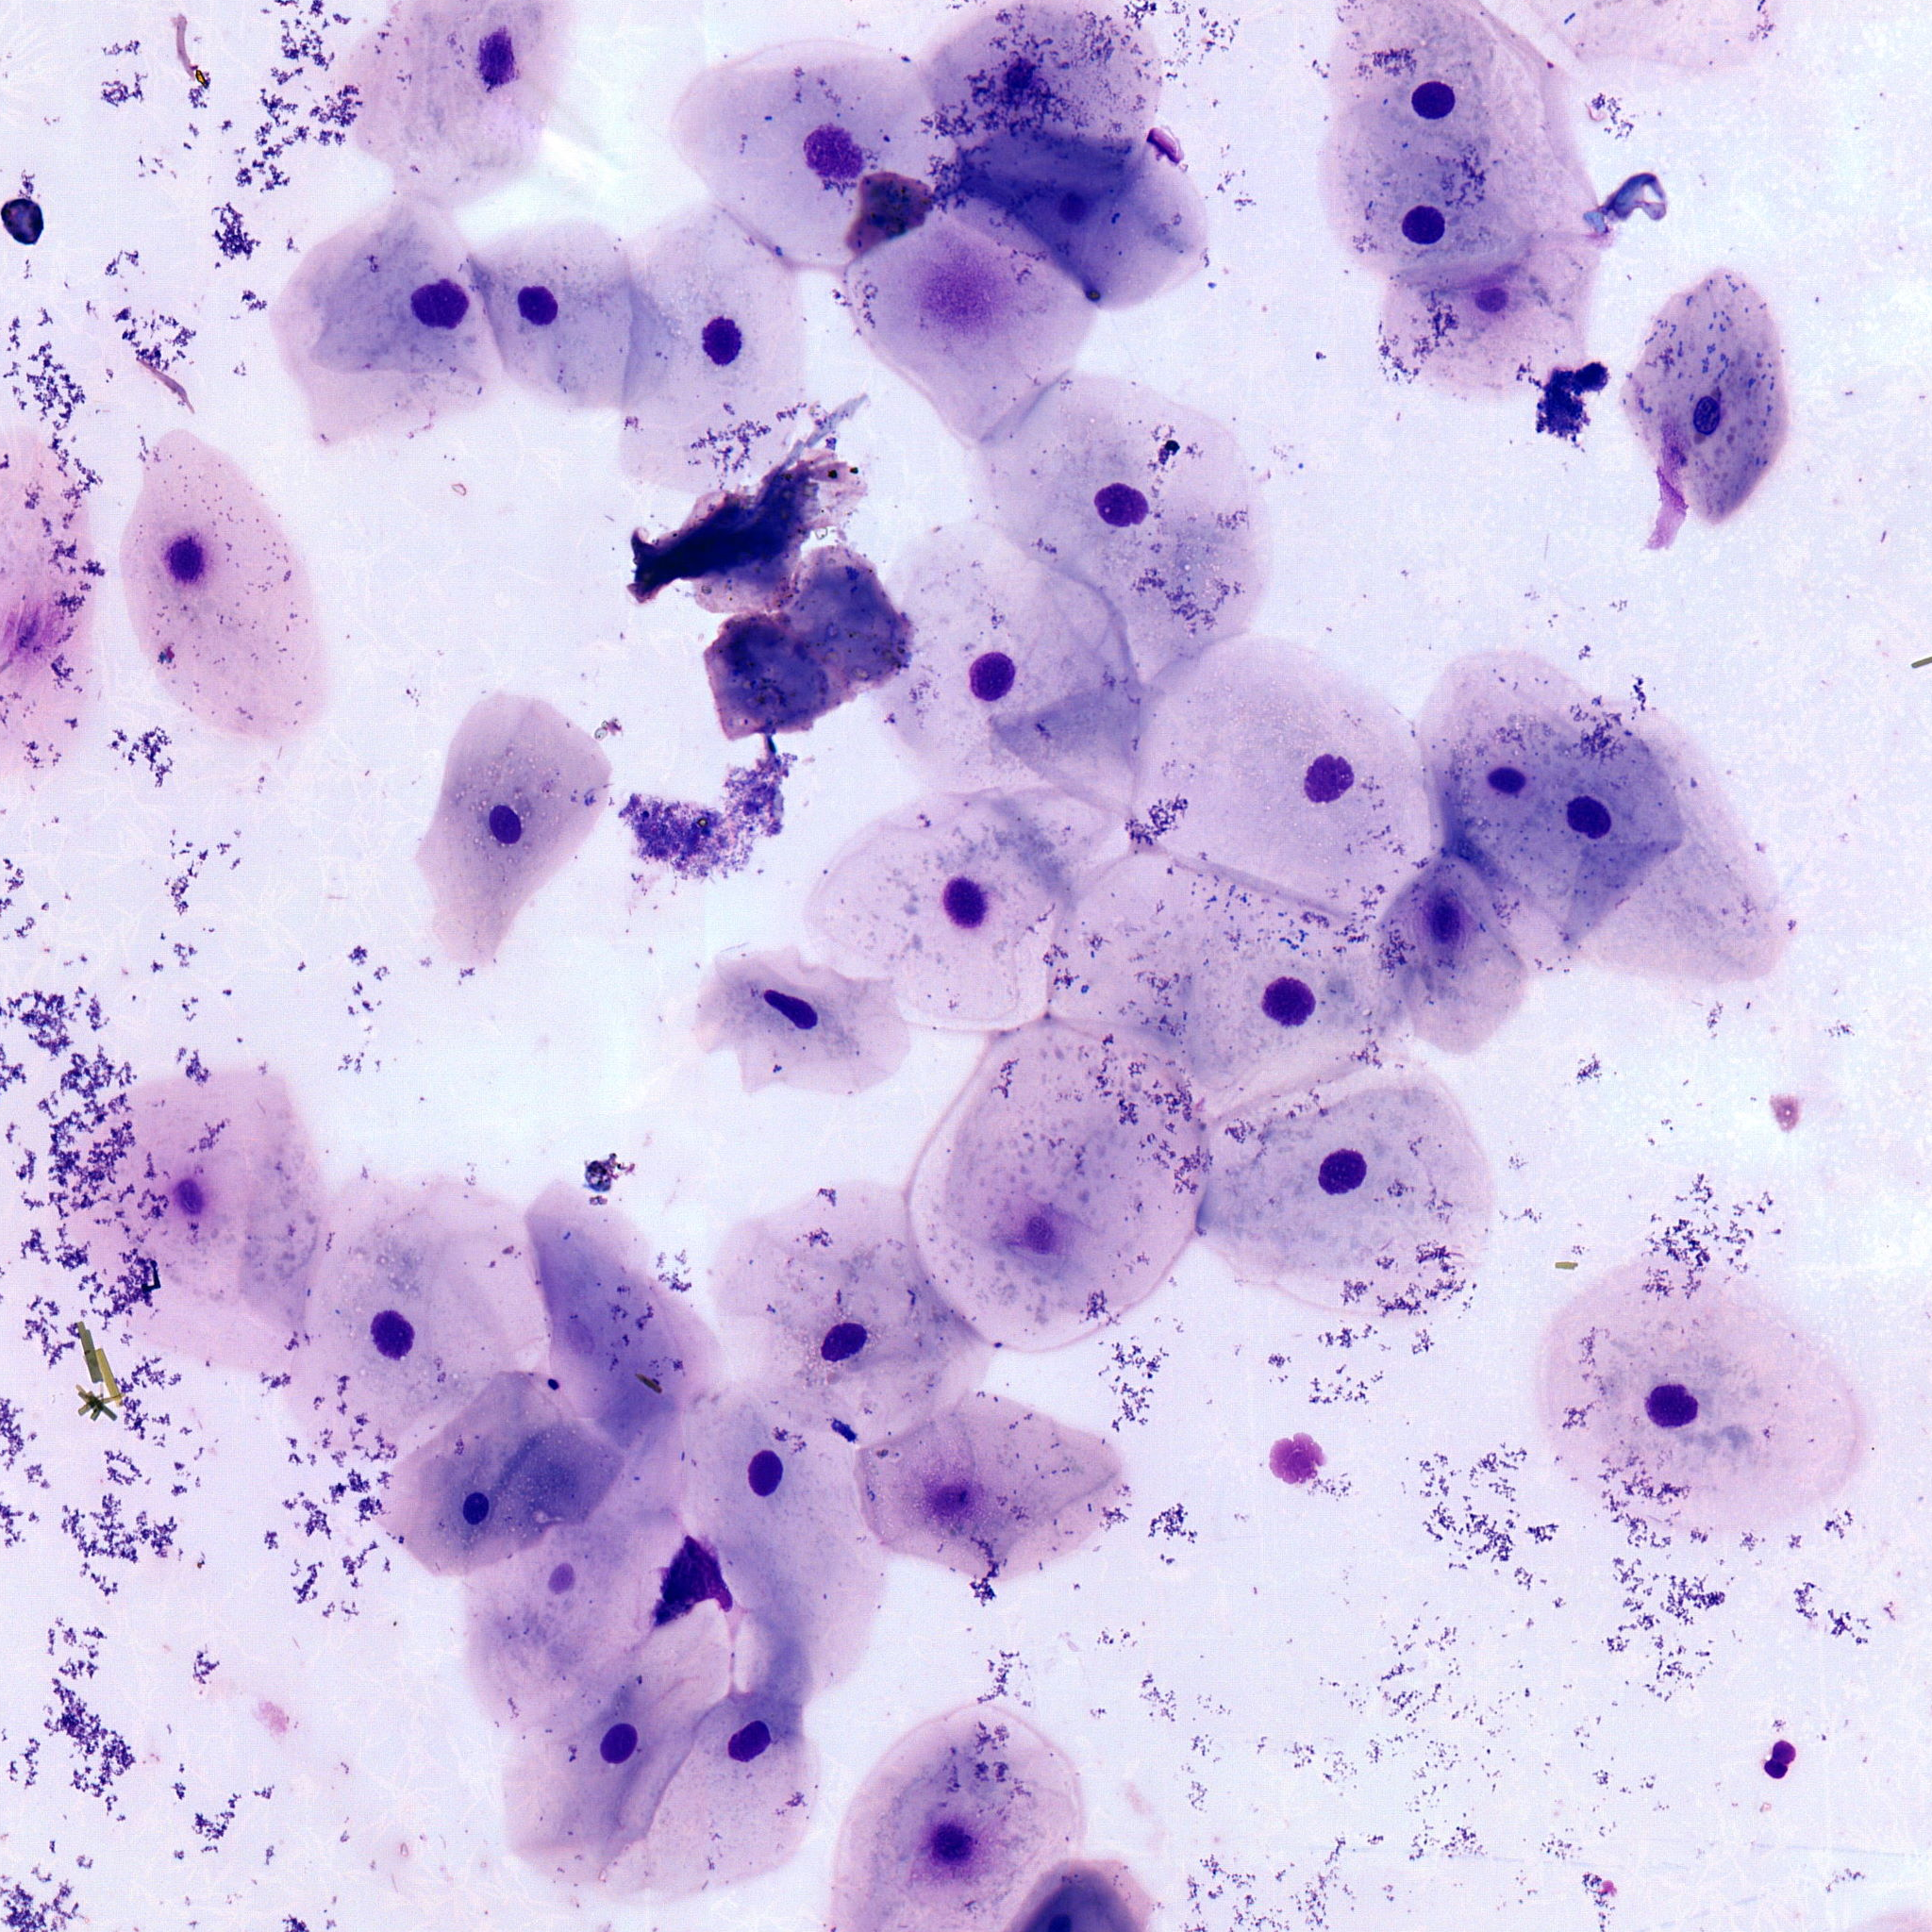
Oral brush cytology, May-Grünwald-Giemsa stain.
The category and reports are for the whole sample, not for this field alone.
Cytological category of the sample: I of IV, benign squamous cells without atypia.
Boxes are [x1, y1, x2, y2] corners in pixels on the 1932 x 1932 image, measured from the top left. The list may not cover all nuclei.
Nuclei: [481, 33, 514, 84]; [1007, 58, 1032, 88]; [1410, 80, 1456, 120]; [806, 126, 862, 178]; [1057, 192, 1089, 224]; [1401, 205, 1445, 245]; [1474, 286, 1509, 313]; [410, 279, 469, 328]; [516, 286, 558, 325]; [701, 316, 742, 366]; [1693, 396, 1719, 434]; [1093, 482, 1149, 526]; [163, 535, 205, 583]; [968, 651, 1015, 702]; [1303, 753, 1354, 803]; [1487, 765, 1526, 795]; [1566, 795, 1611, 839]; [488, 804, 523, 845]; [941, 875, 988, 928]; [1435, 904, 1461, 939]; [1261, 976, 1315, 1026]; [760, 989, 817, 1030]; [1318, 1149, 1367, 1194]; [173, 1177, 205, 1215]; [1021, 1213, 1057, 1253]; [370, 1309, 414, 1359]; [821, 1321, 868, 1362]; [1645, 1383, 1699, 1427]; [747, 1450, 783, 1496]; [461, 1491, 491, 1525]; [548, 1563, 575, 1592]; [726, 1720, 772, 1762]; [599, 1723, 638, 1764]; [930, 1824, 971, 1865]; [1048, 1913, 1072, 1931]
Original report on the patient: Normal.
Later read of this slide: NILM.